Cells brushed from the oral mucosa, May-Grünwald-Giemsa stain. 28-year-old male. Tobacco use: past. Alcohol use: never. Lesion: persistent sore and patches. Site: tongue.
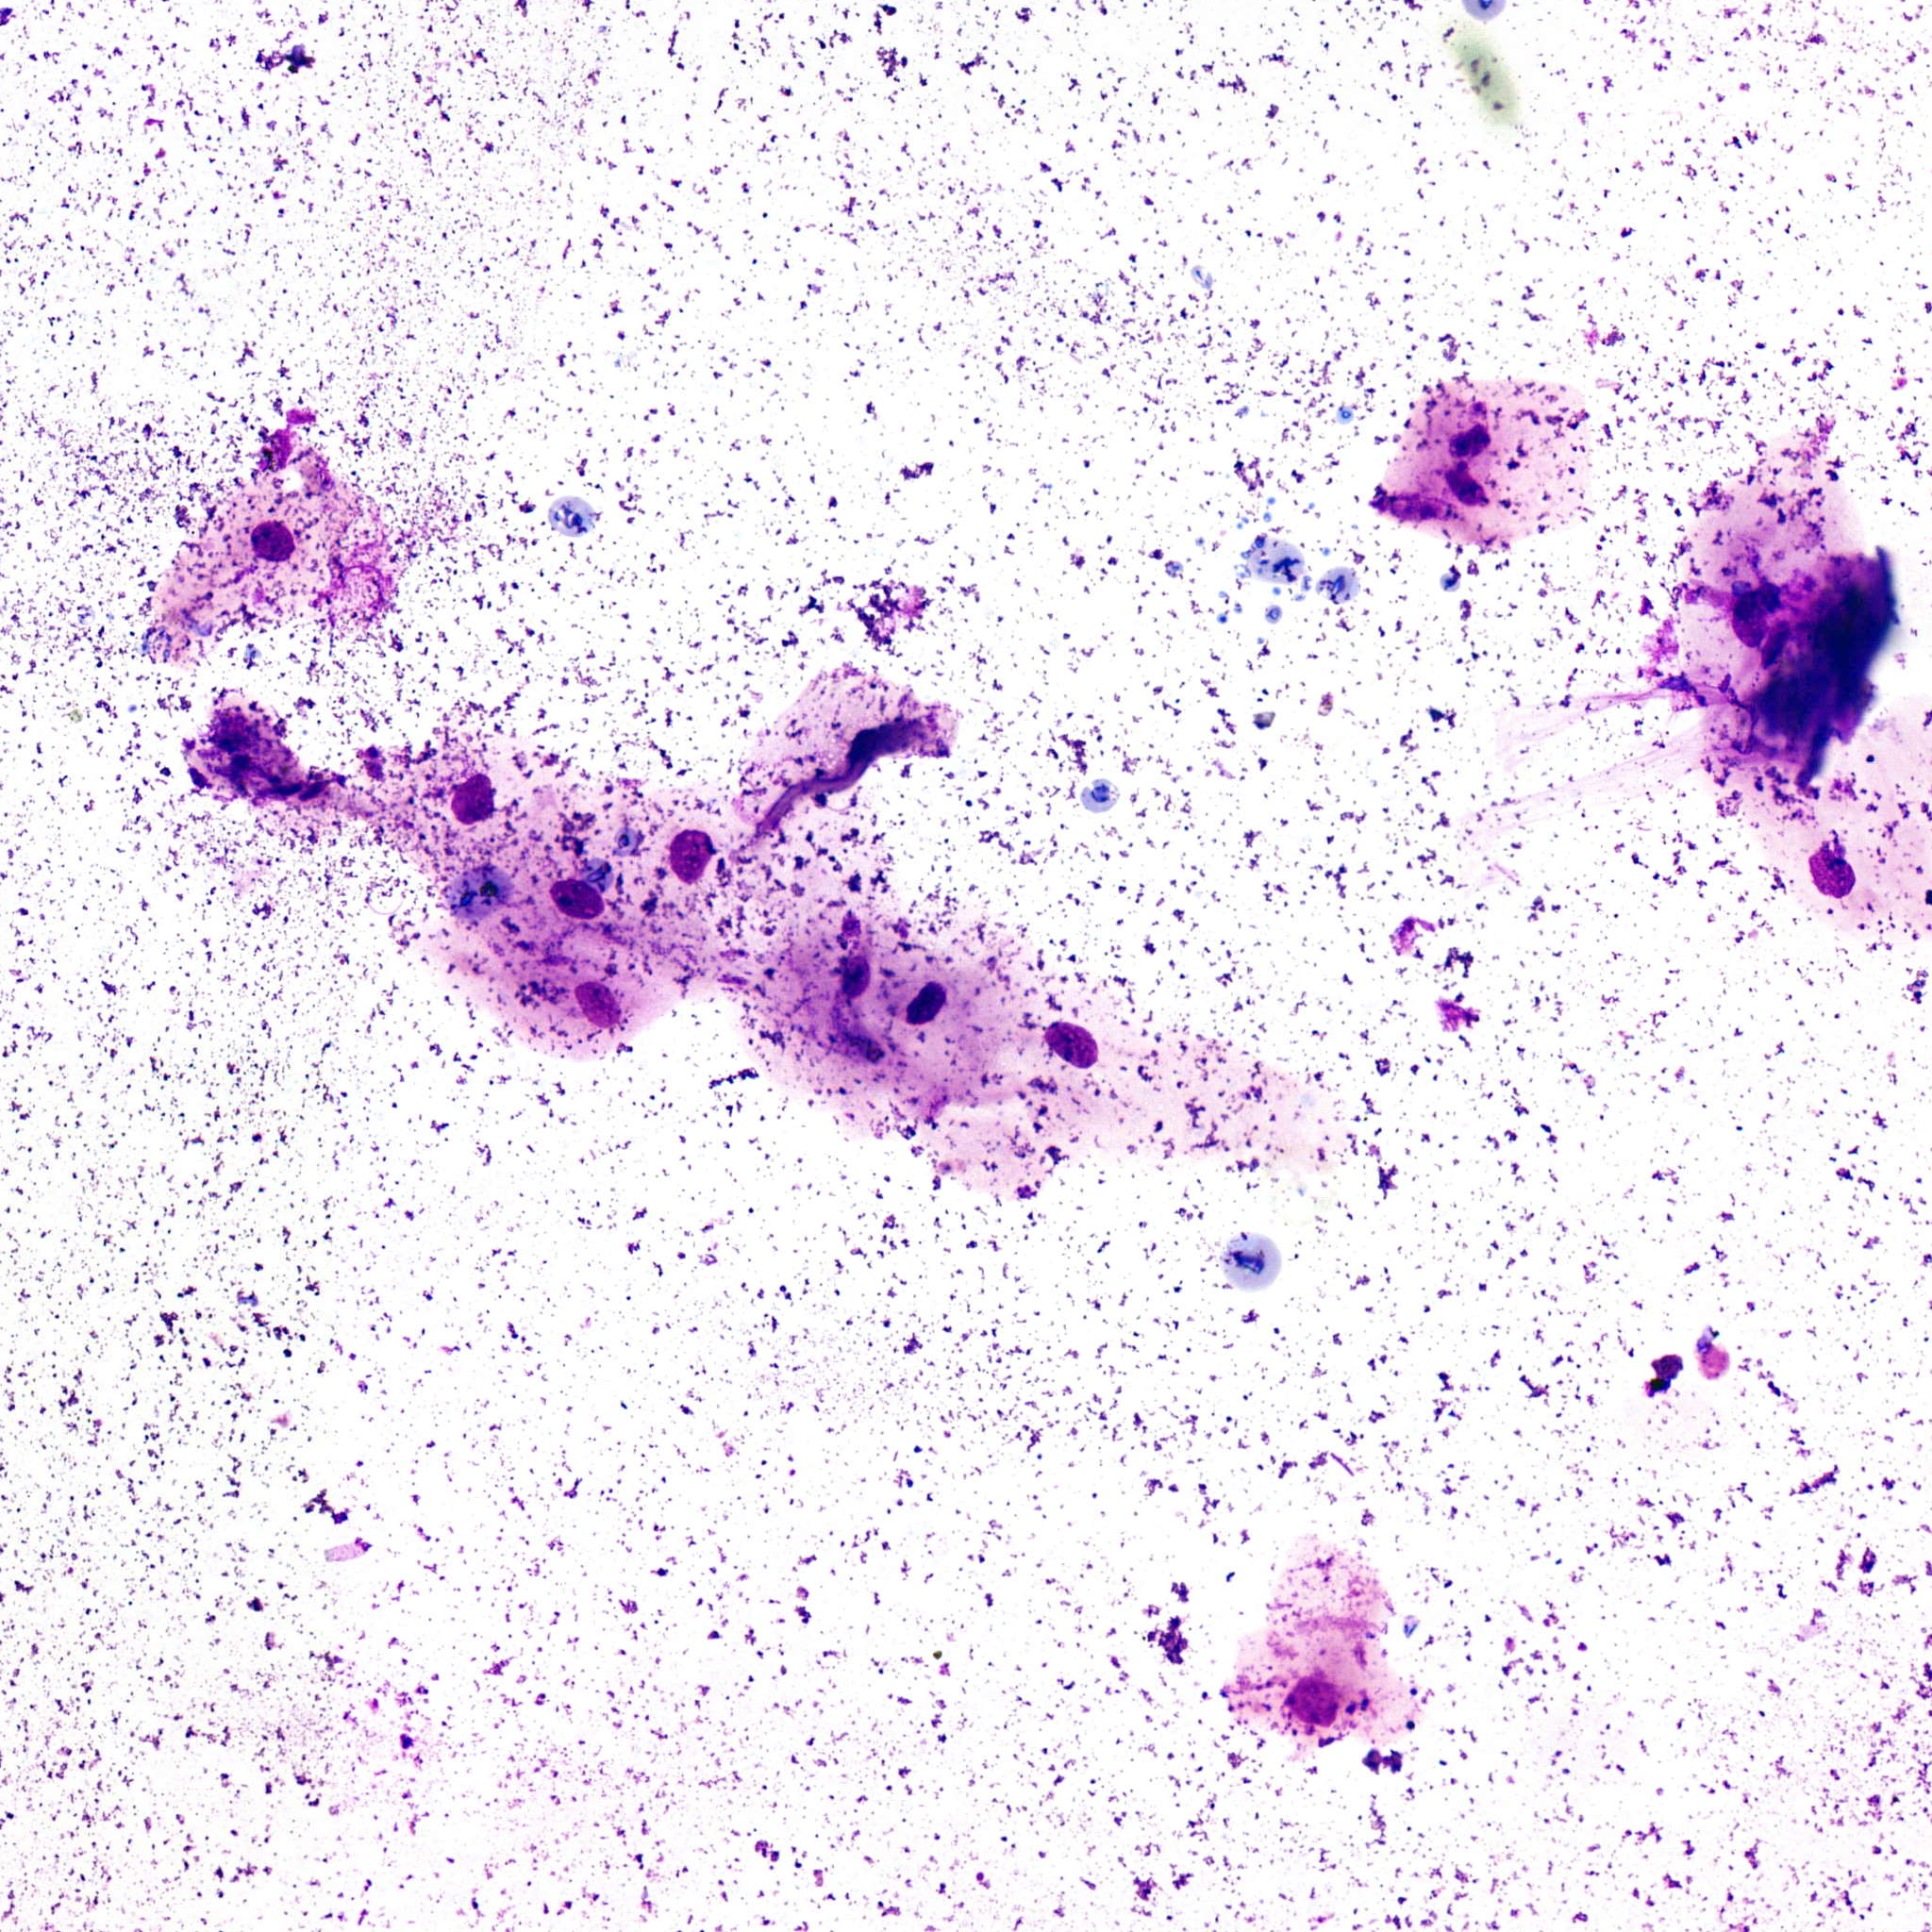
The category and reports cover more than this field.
The sample was graded category I on a scale from I to IV: benign squamous cells without atypia.
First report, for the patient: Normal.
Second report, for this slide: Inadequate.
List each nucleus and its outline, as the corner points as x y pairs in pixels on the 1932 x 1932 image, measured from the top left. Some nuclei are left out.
1. Nucleus: [1449 439 1449 451 1451 455 1455 457 1471 457 1488 446 1490 431 1483 425 1475 425 1468 433 1453 435]
2. Nucleus: [1448 475 1450 488 1461 504 1465 506 1480 506 1484 504 1486 494 1478 480 1463 473 1451 473]
3. Nucleus: [251 531 251 545 258 558 282 560 288 558 293 550 292 536 279 521 259 523]
4. Nucleus: [1734 610 1734 625 1740 639 1747 646 1757 646 1762 642 1766 639 1768 632 1768 617 1762 609 1762 598 1758 594 1748 594]
5. Nucleus: [453 796 451 808 456 818 461 823 472 824 476 820 482 820 491 815 493 810 494 789 491 785 490 778 485 774 476 773 460 784 452 784]
6. Nucleus: [668 845 670 867 679 879 687 883 695 882 700 878 709 858 716 853 709 836 704 831 696 829 681 831 673 838]
7. Nucleus: [549 890 556 907 559 911 568 916 587 919 598 915 603 910 604 906 601 895 584 880 573 878 557 880]
8. Nucleus: [842 957 841 991 850 996 858 995 866 989 870 978 870 967 865 955 849 954 846 957]
9. Nucleus: [906 1007 906 1020 908 1023 920 1024 931 1021 946 1002 945 989 939 982 928 981 918 991 917 994]
10. Nucleus: [576 985 575 996 582 1012 591 1023 599 1027 611 1027 619 1023 620 1008 607 986 599 982 585 982]
11. Nucleus: [1044 1027 1044 1041 1048 1044 1049 1056 1055 1053 1062 1059 1079 1068 1089 1067 1096 1061 1096 1041 1084 1027 1062 1021 1052 1022]
12. Nucleus: [1287 1695 1287 1708 1301 1719 1322 1726 1330 1726 1339 1716 1340 1694 1323 1676 1300 1678]